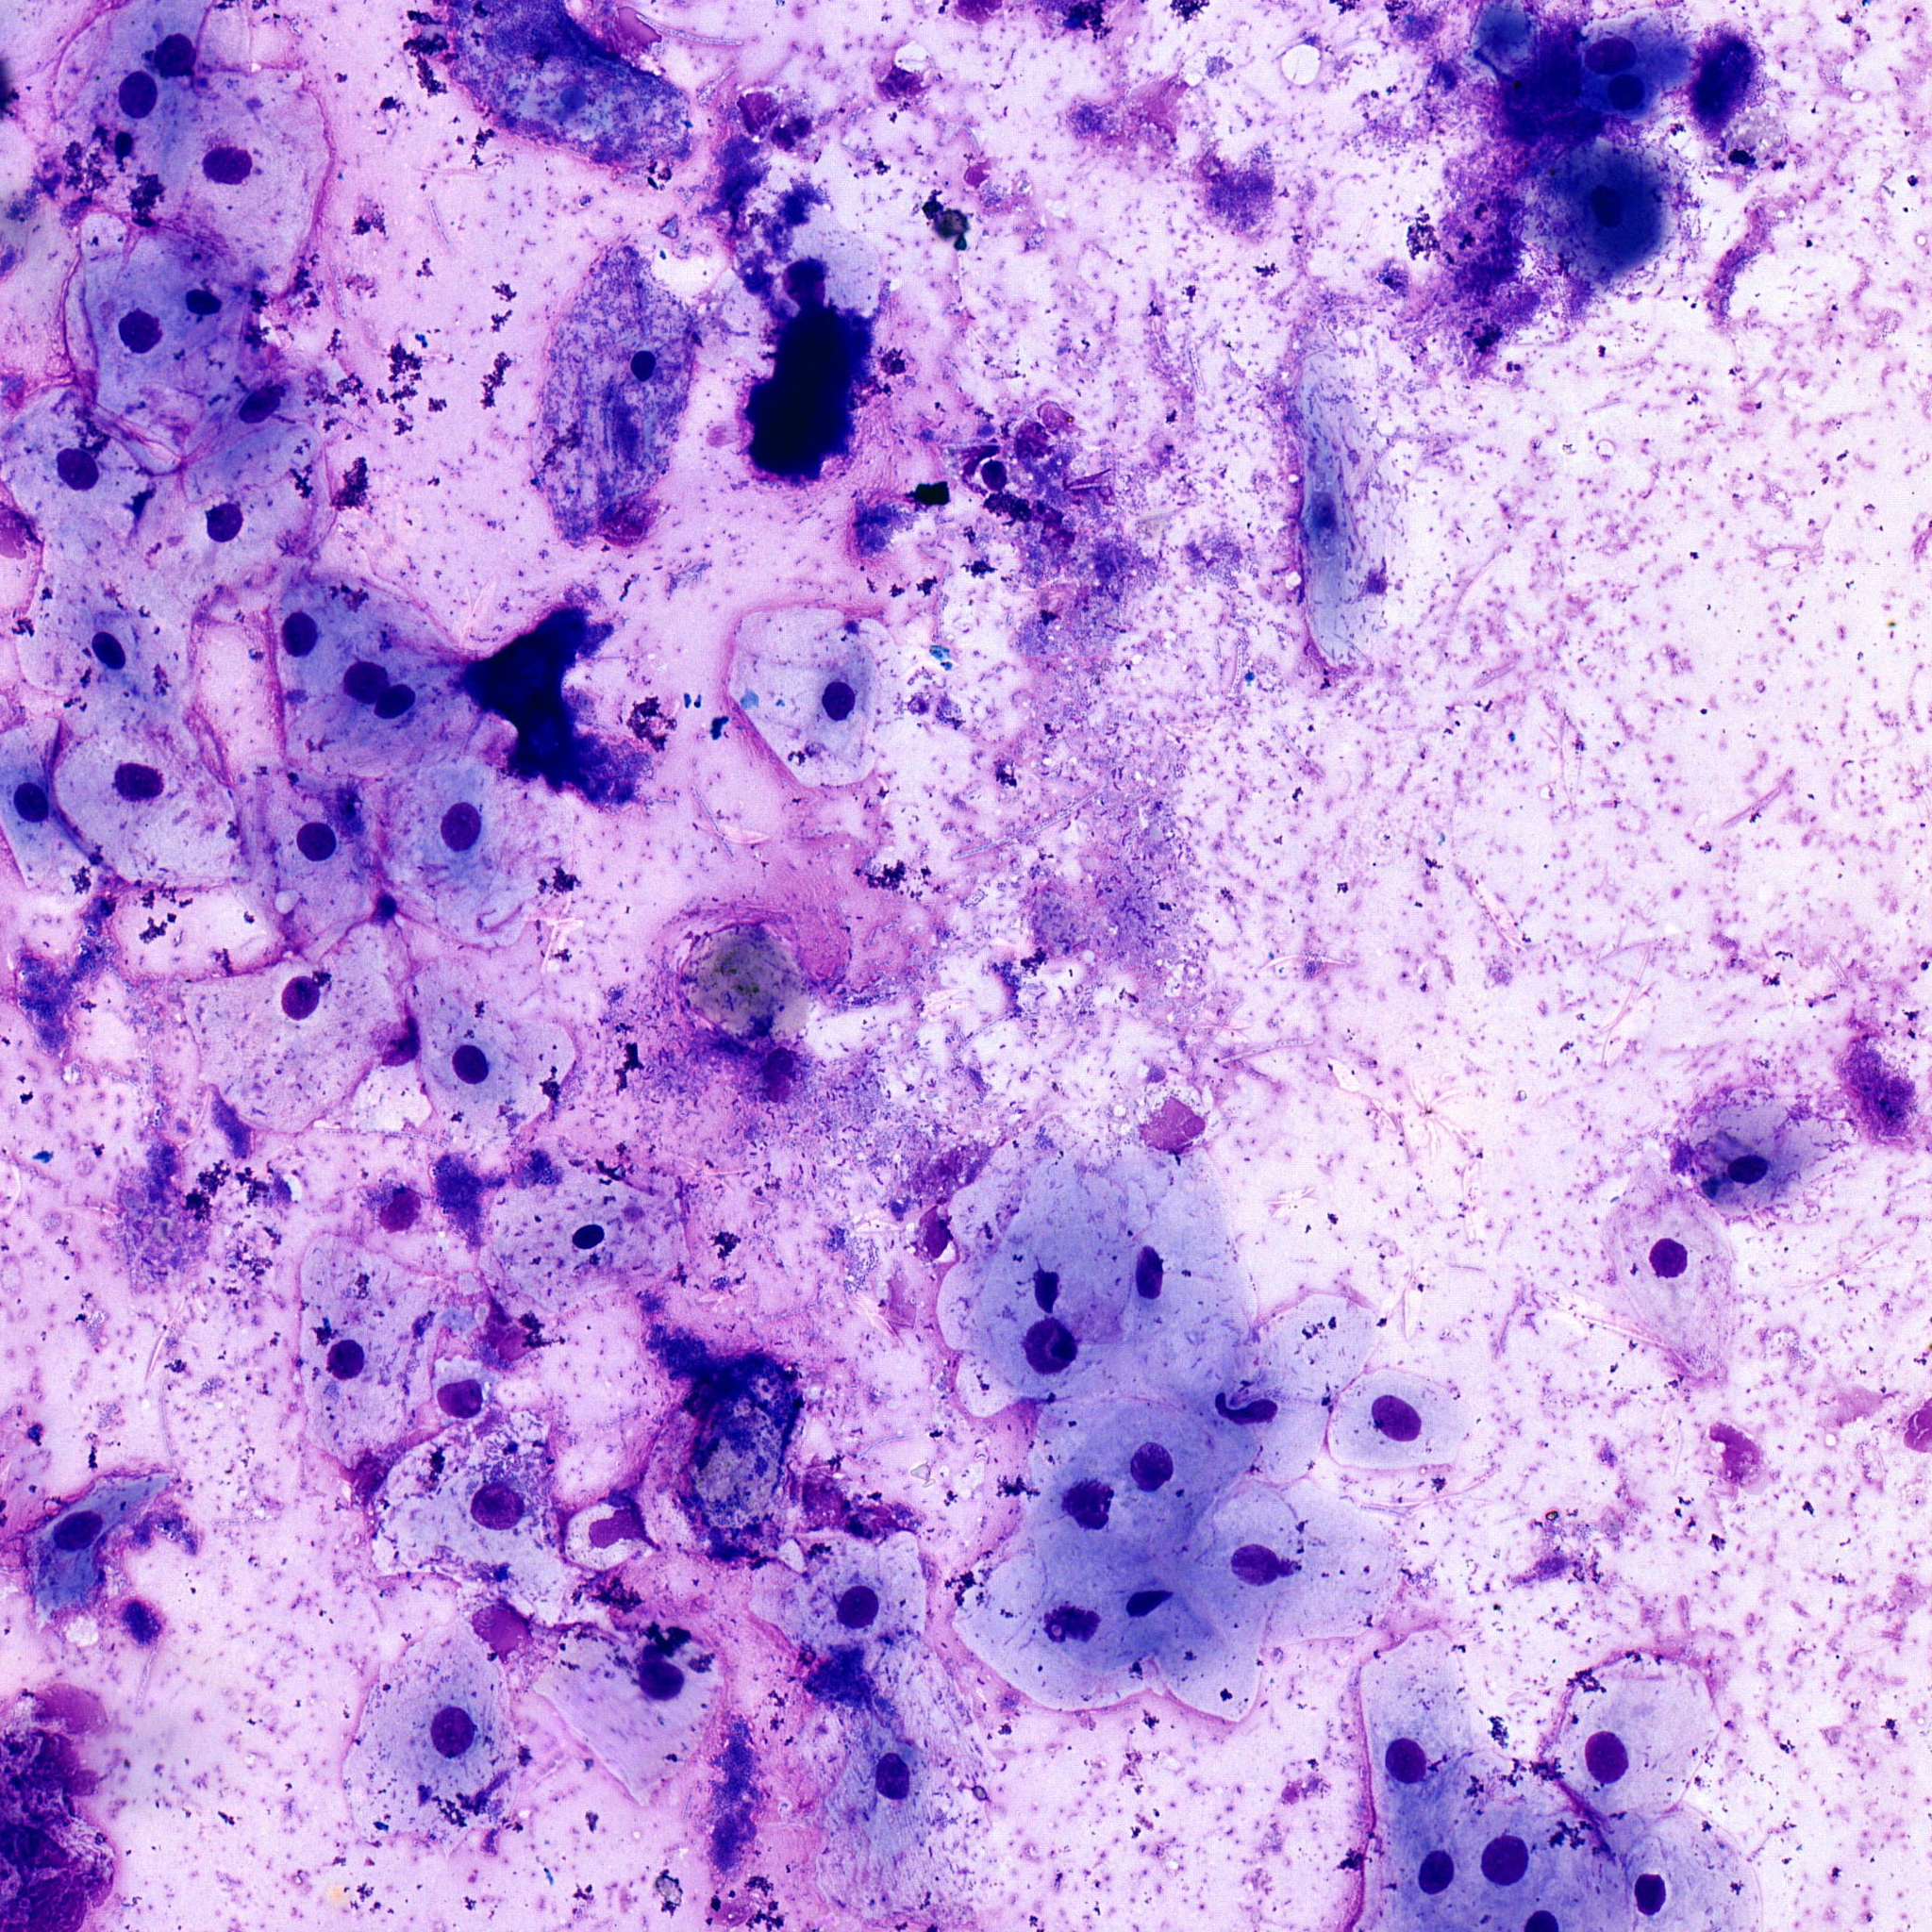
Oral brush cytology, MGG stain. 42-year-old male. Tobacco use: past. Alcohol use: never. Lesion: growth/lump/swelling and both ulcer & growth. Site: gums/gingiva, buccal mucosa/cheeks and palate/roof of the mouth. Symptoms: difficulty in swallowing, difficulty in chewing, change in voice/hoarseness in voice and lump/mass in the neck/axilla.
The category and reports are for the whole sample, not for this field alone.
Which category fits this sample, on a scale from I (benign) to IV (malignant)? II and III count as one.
Category II or III: mild changes up to atypical or suspicious cells, not definitely malignant.
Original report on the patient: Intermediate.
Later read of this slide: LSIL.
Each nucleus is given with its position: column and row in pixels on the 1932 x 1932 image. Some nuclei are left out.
Nuclei: column 173, row 55; column 1610, row 56; column 1626, row 92; column 137, row 94; column 227, row 165; column 1607, row 205; column 203, row 302; column 140, row 330; column 643, row 366; column 259, row 407; column 77, row 468; column 224, row 522; column 299, row 633; column 108, row 650; column 364, row 681; column 838, row 701; column 396, row 702; column 138, row 782; column 31, row 802; column 460, row 826; column 316, row 841; column 300, row 998; column 470, row 1064; column 1748, row 1169; column 588, row 1236; column 1667, row 1257; column 1149, row 1272; column 1046, row 1289; column 1049, row 1346; column 345, row 1359; column 1254, row 1411; column 1395, row 1417; column 1151, row 1467; column 1087, row 1505; column 497, row 1507; column 77, row 1531; column 1255, row 1565; column 1147, row 1603; column 857, row 1607; column 1071, row 1622; column 659, row 1679; column 454, row 1732; column 1607, row 1758; column 1405, row 1760; column 892, row 1776; column 1504, row 1860; column 1435, row 1872; column 1649, row 1894; column 1541, row 1921